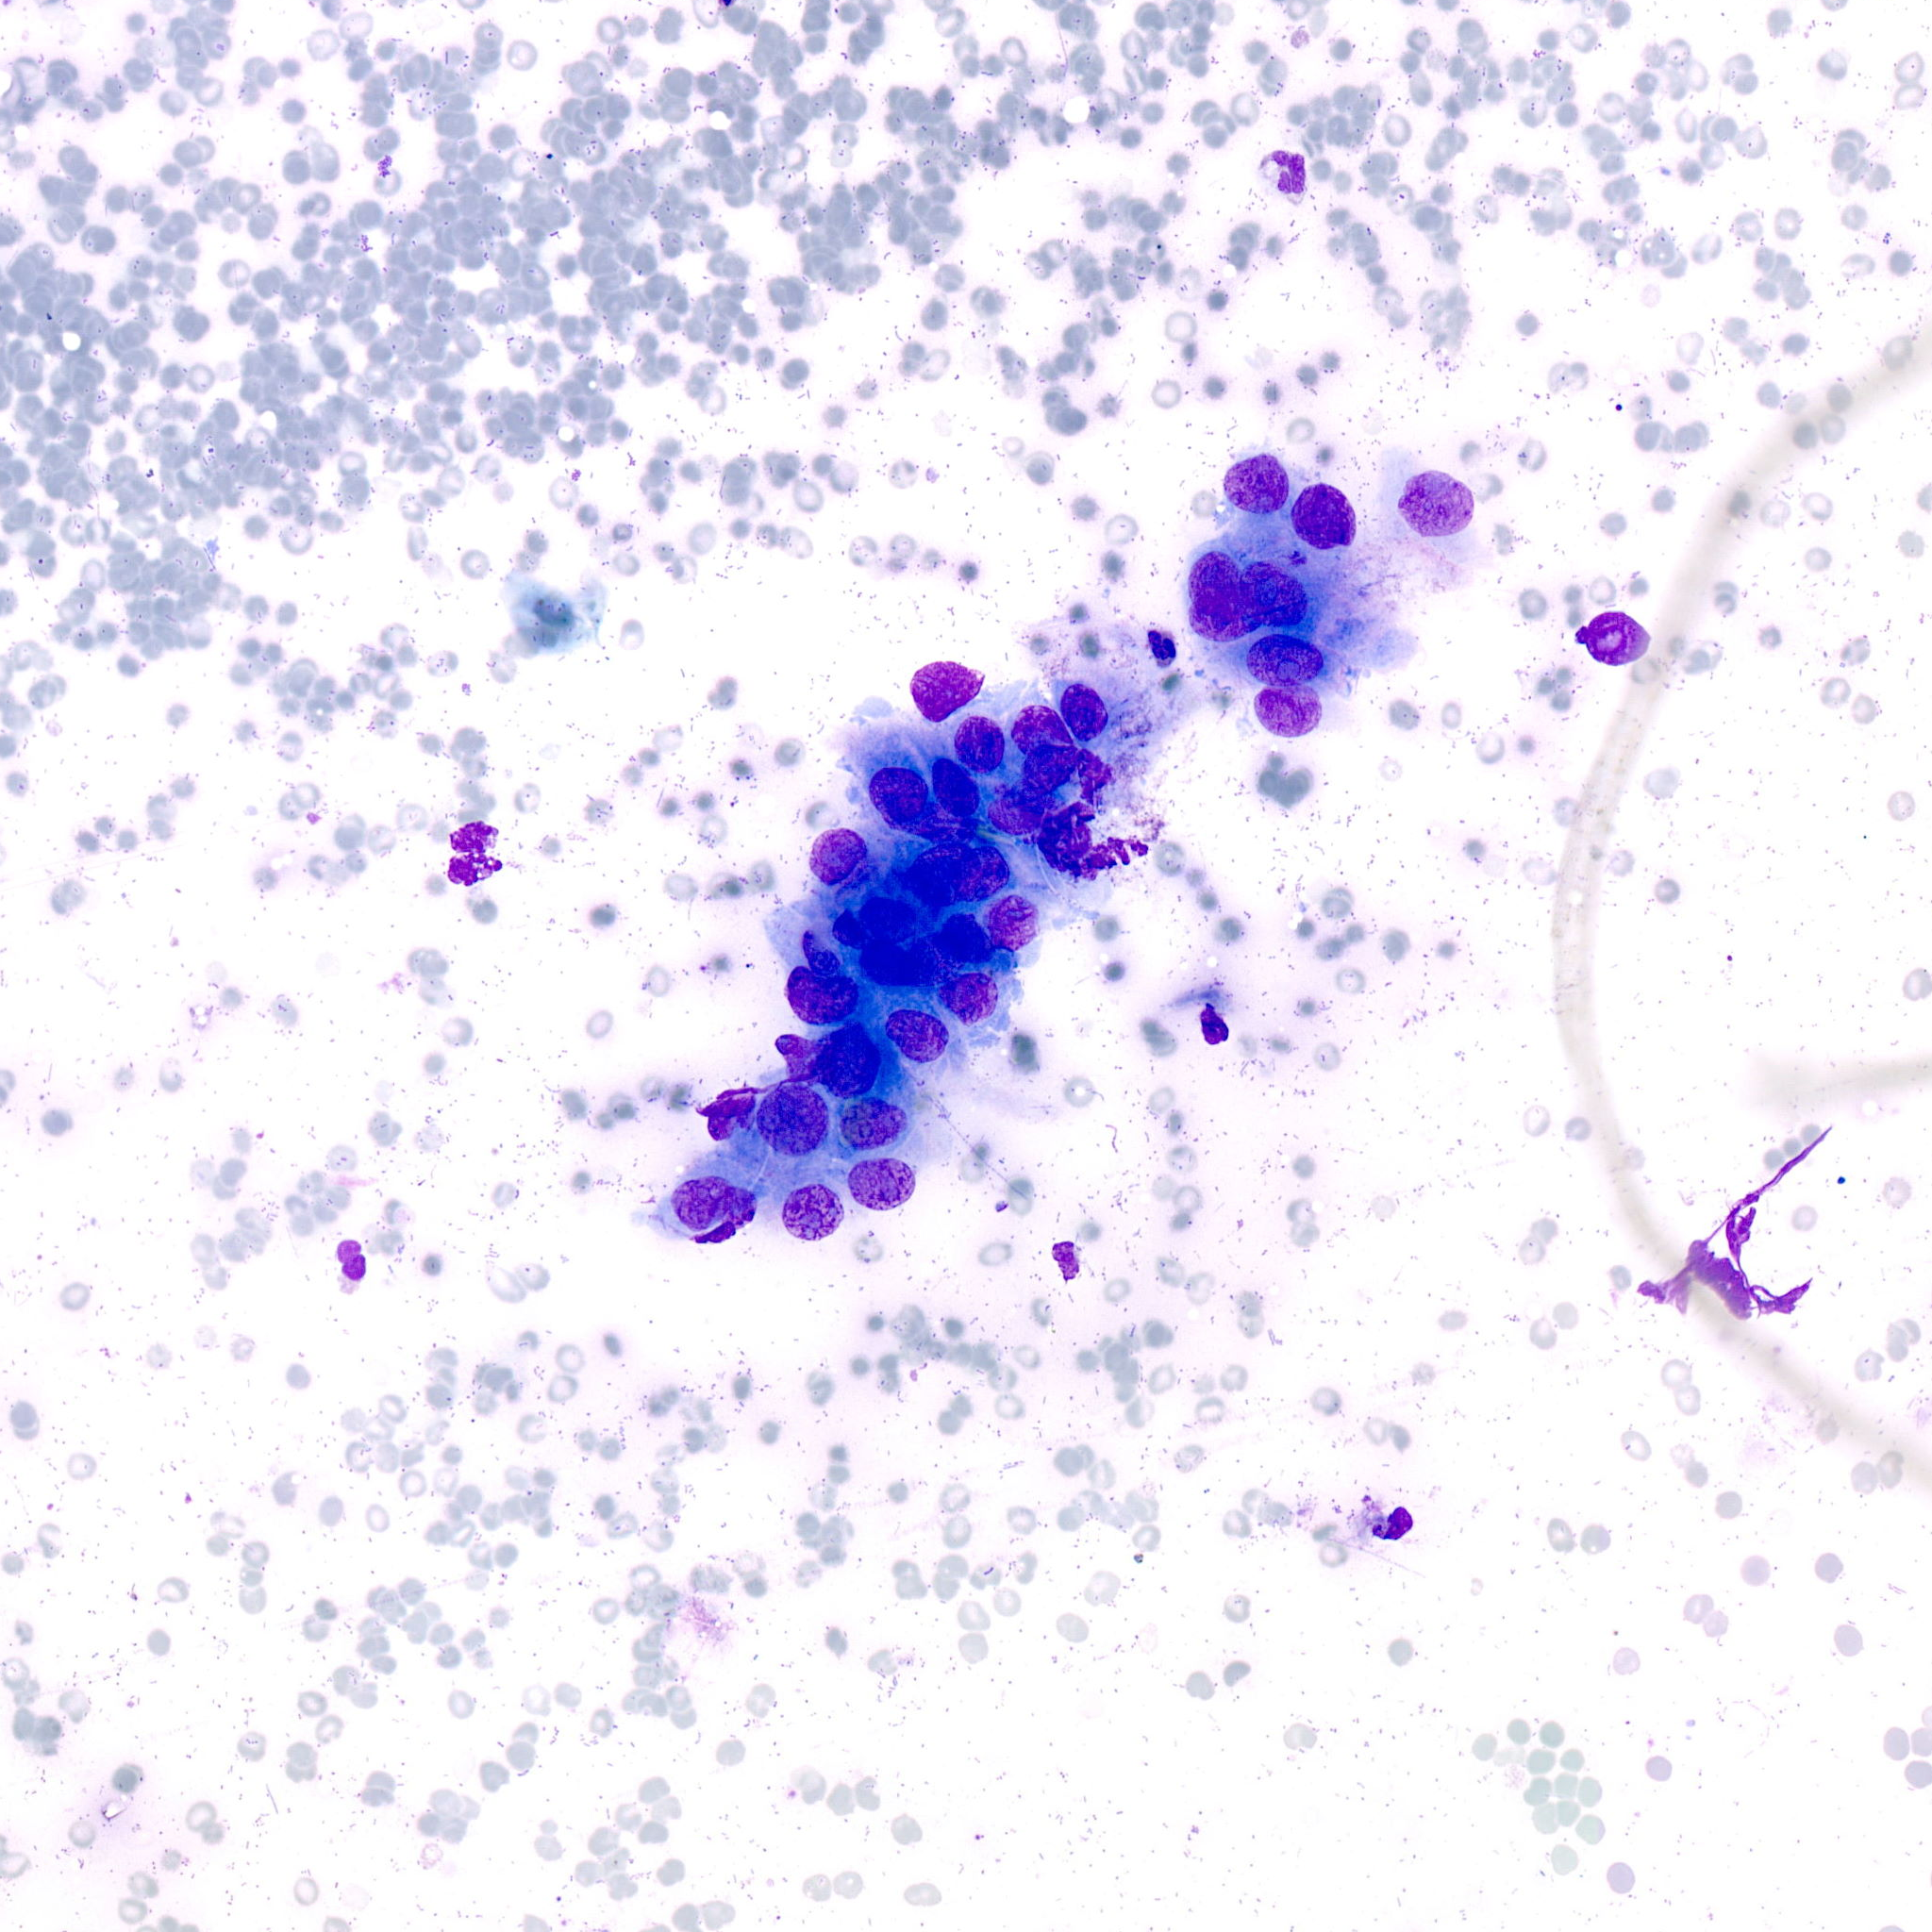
Oral exfoliative cytology (brush sample), May-Grünwald-Giemsa stain.
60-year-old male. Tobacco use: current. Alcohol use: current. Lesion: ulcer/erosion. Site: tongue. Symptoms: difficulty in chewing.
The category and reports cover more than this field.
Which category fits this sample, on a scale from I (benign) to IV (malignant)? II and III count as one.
Category II or III: changes from mild to suspicious, short of a definite malignant diagnosis.
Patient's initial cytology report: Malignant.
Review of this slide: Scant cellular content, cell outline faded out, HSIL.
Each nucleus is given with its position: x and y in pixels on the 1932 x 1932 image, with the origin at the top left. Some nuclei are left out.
Nuclei: x=1277, y=595; x=1224, y=598; x=1286, y=661; x=1083, y=712; x=980, y=744; x=1053, y=768; x=956, y=787; x=899, y=796; x=1014, y=815; x=942, y=823; x=838, y=856; x=985, y=874; x=943, y=875; x=890, y=917; x=965, y=940; x=898, y=963; x=822, y=995; x=916, y=1035; x=849, y=1060; x=791, y=1121; x=873, y=1123